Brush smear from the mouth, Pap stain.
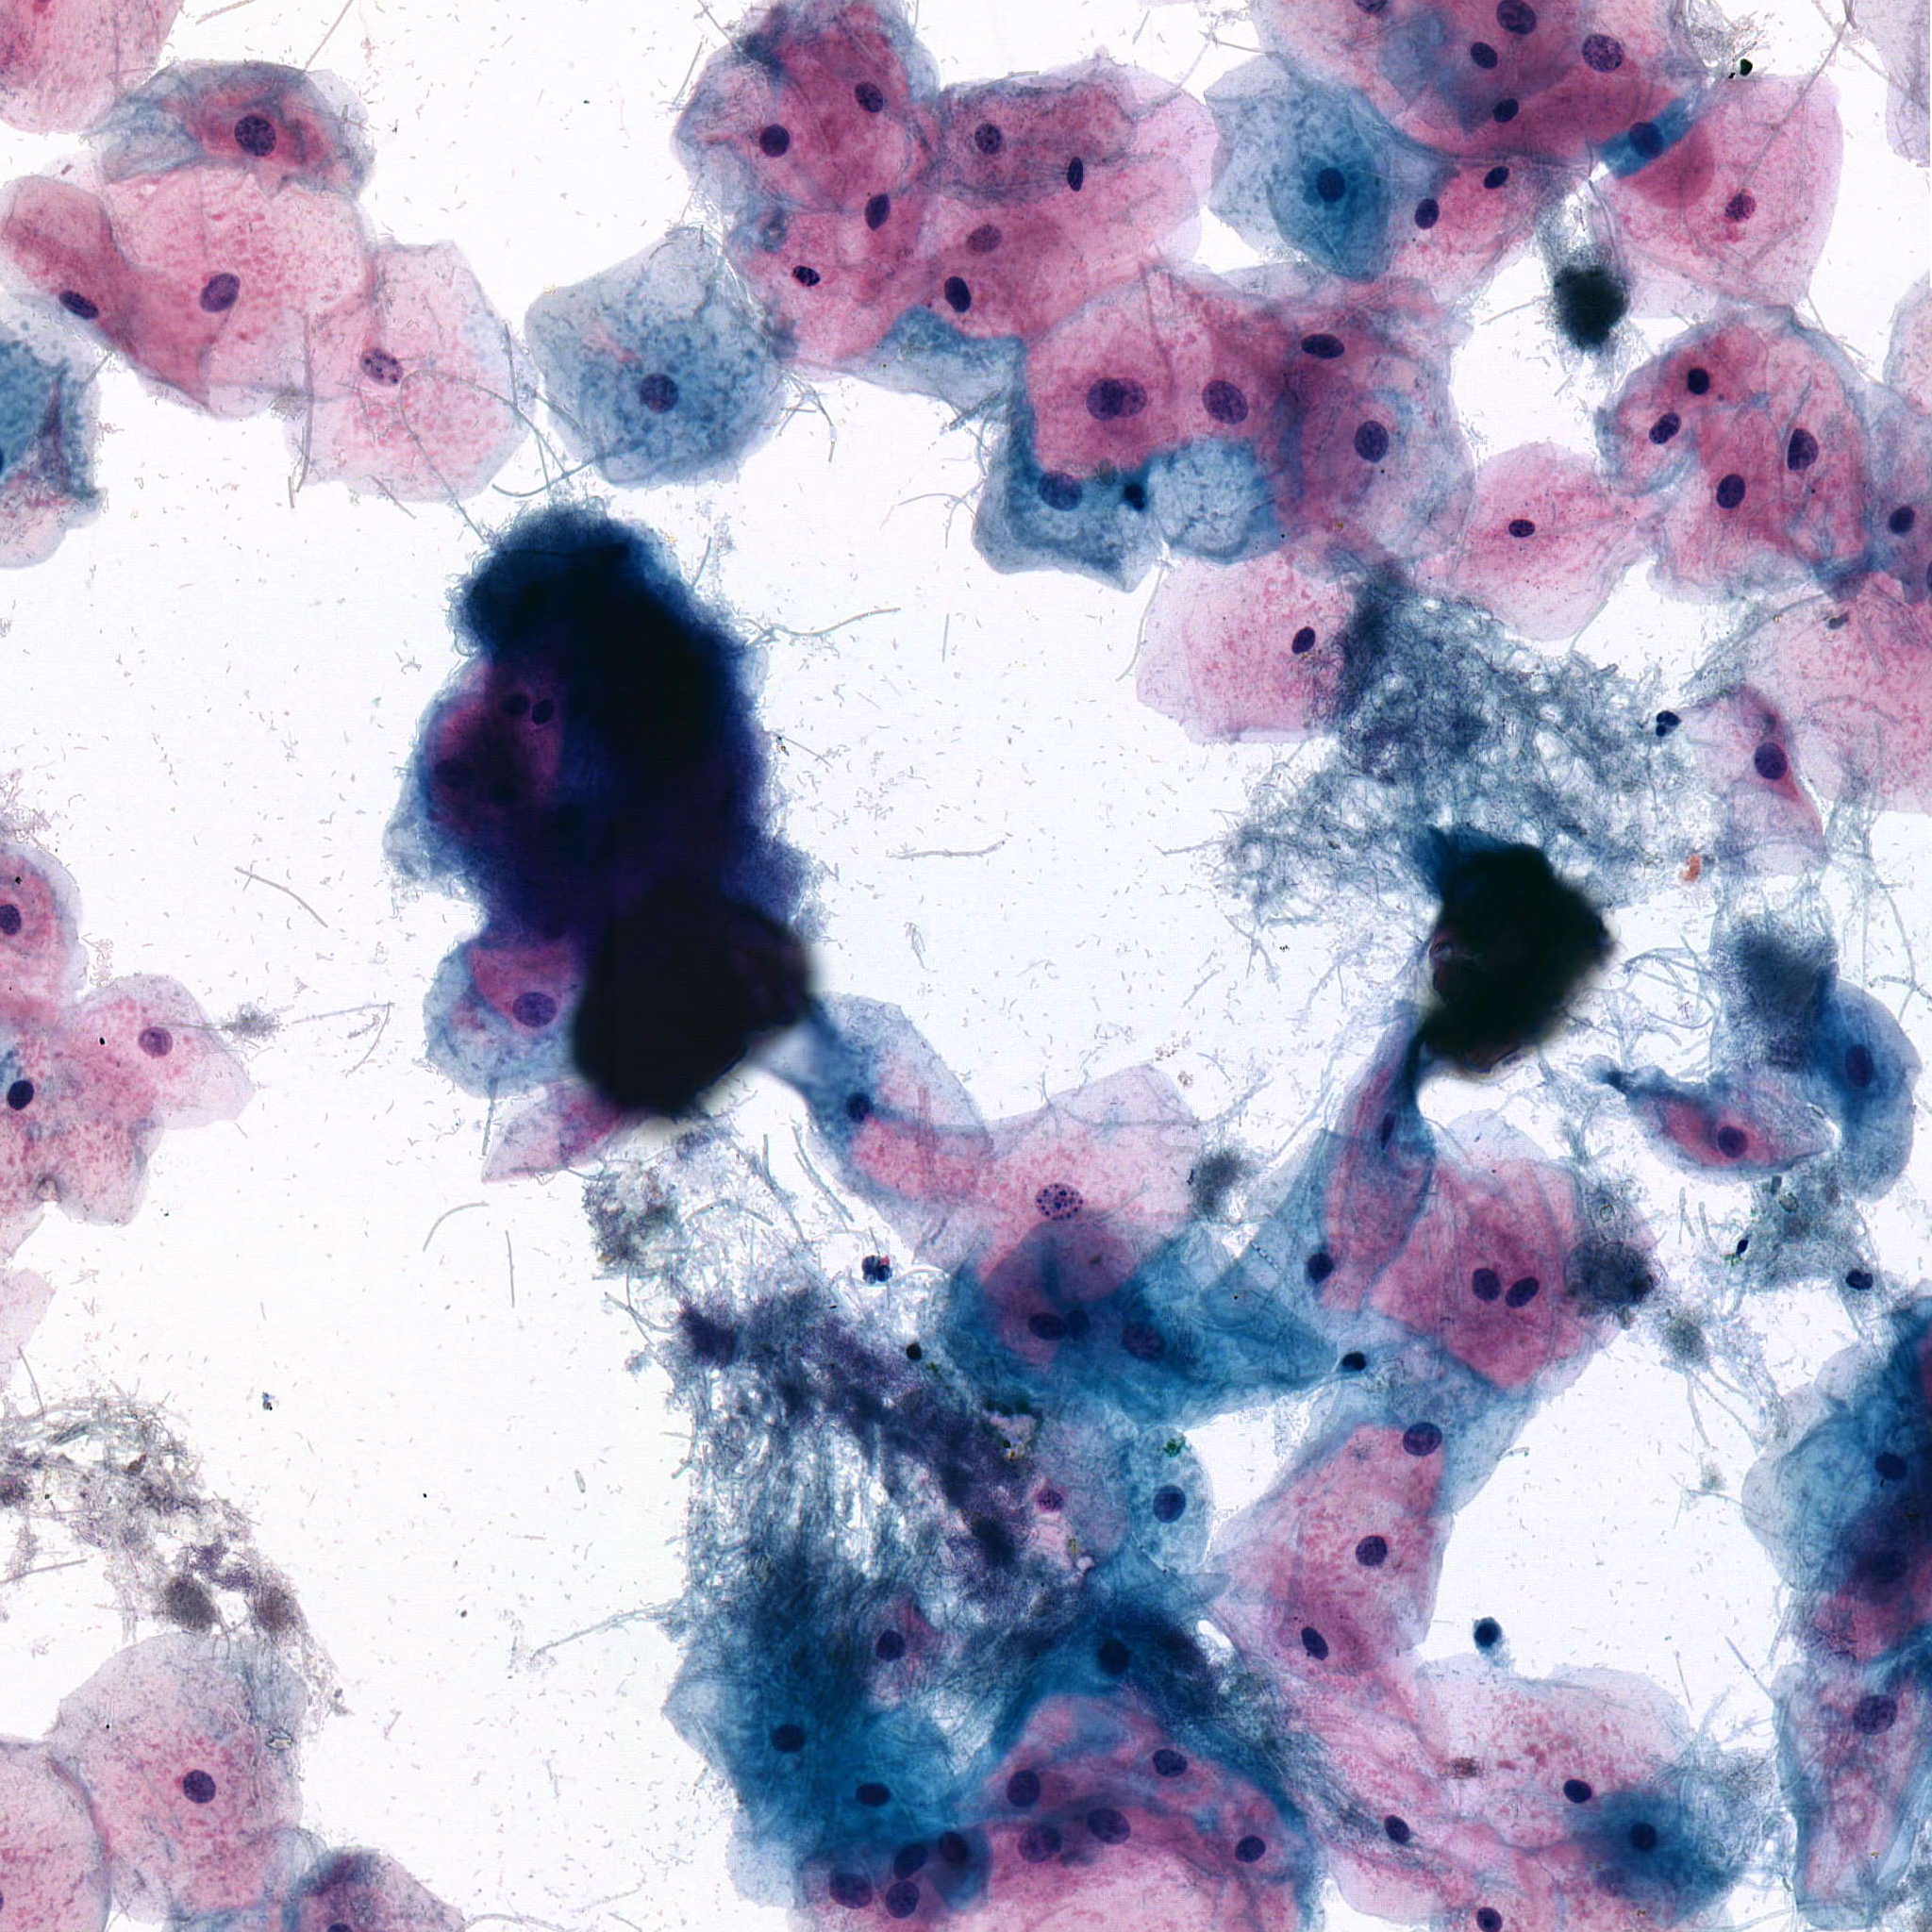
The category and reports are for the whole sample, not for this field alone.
Sample category II or III (scale I to IV): mild changes up to atypical or suspicious cells, not definitely malignant.
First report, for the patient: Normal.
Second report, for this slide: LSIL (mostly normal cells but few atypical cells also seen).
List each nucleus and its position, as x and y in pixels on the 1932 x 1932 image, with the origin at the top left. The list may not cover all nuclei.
Nuclei: x=1516, y=18; x=1603, y=53; x=1483, y=55; x=869, y=98; x=1506, y=110; x=256, y=136; x=988, y=139; x=1646, y=140; x=774, y=141; x=1075, y=174; x=1497, y=178; x=1331, y=185; x=877, y=211; x=1427, y=213; x=983, y=238; x=806, y=276; x=220, y=292; x=958, y=294; x=80, y=304; x=1322, y=346; x=383, y=369; x=1698, y=381; x=658, y=393; x=1115, y=399; x=1224, y=402; x=1664, y=428; x=1371, y=441; x=1803, y=450; x=1730, y=491; x=1059, y=491; x=1902, y=520; x=1522, y=529; x=1303, y=640; x=1771, y=760; x=10, y=919; x=534, y=1009; x=157, y=1043; x=1859, y=1066; x=20, y=1094; x=860, y=1108; x=1732, y=1142; x=1320, y=1267; x=1486, y=1284; x=1523, y=1292; x=1047, y=1326; x=1143, y=1342; x=1422, y=1440; x=1891, y=1467; x=1169, y=1505; x=1372, y=1550; x=1315, y=1642; x=890, y=1645; x=1114, y=1657; x=1876, y=1715; x=788, y=1738; x=1171, y=1763; x=198, y=1787; x=1023, y=1789; x=1578, y=1791; x=873, y=1794; x=1108, y=1825; x=1397, y=1830; x=1644, y=1836; x=1040, y=1844; x=954, y=1848; x=1250, y=1849; x=911, y=1860; x=850, y=1890; x=902, y=1899; x=1489, y=1919